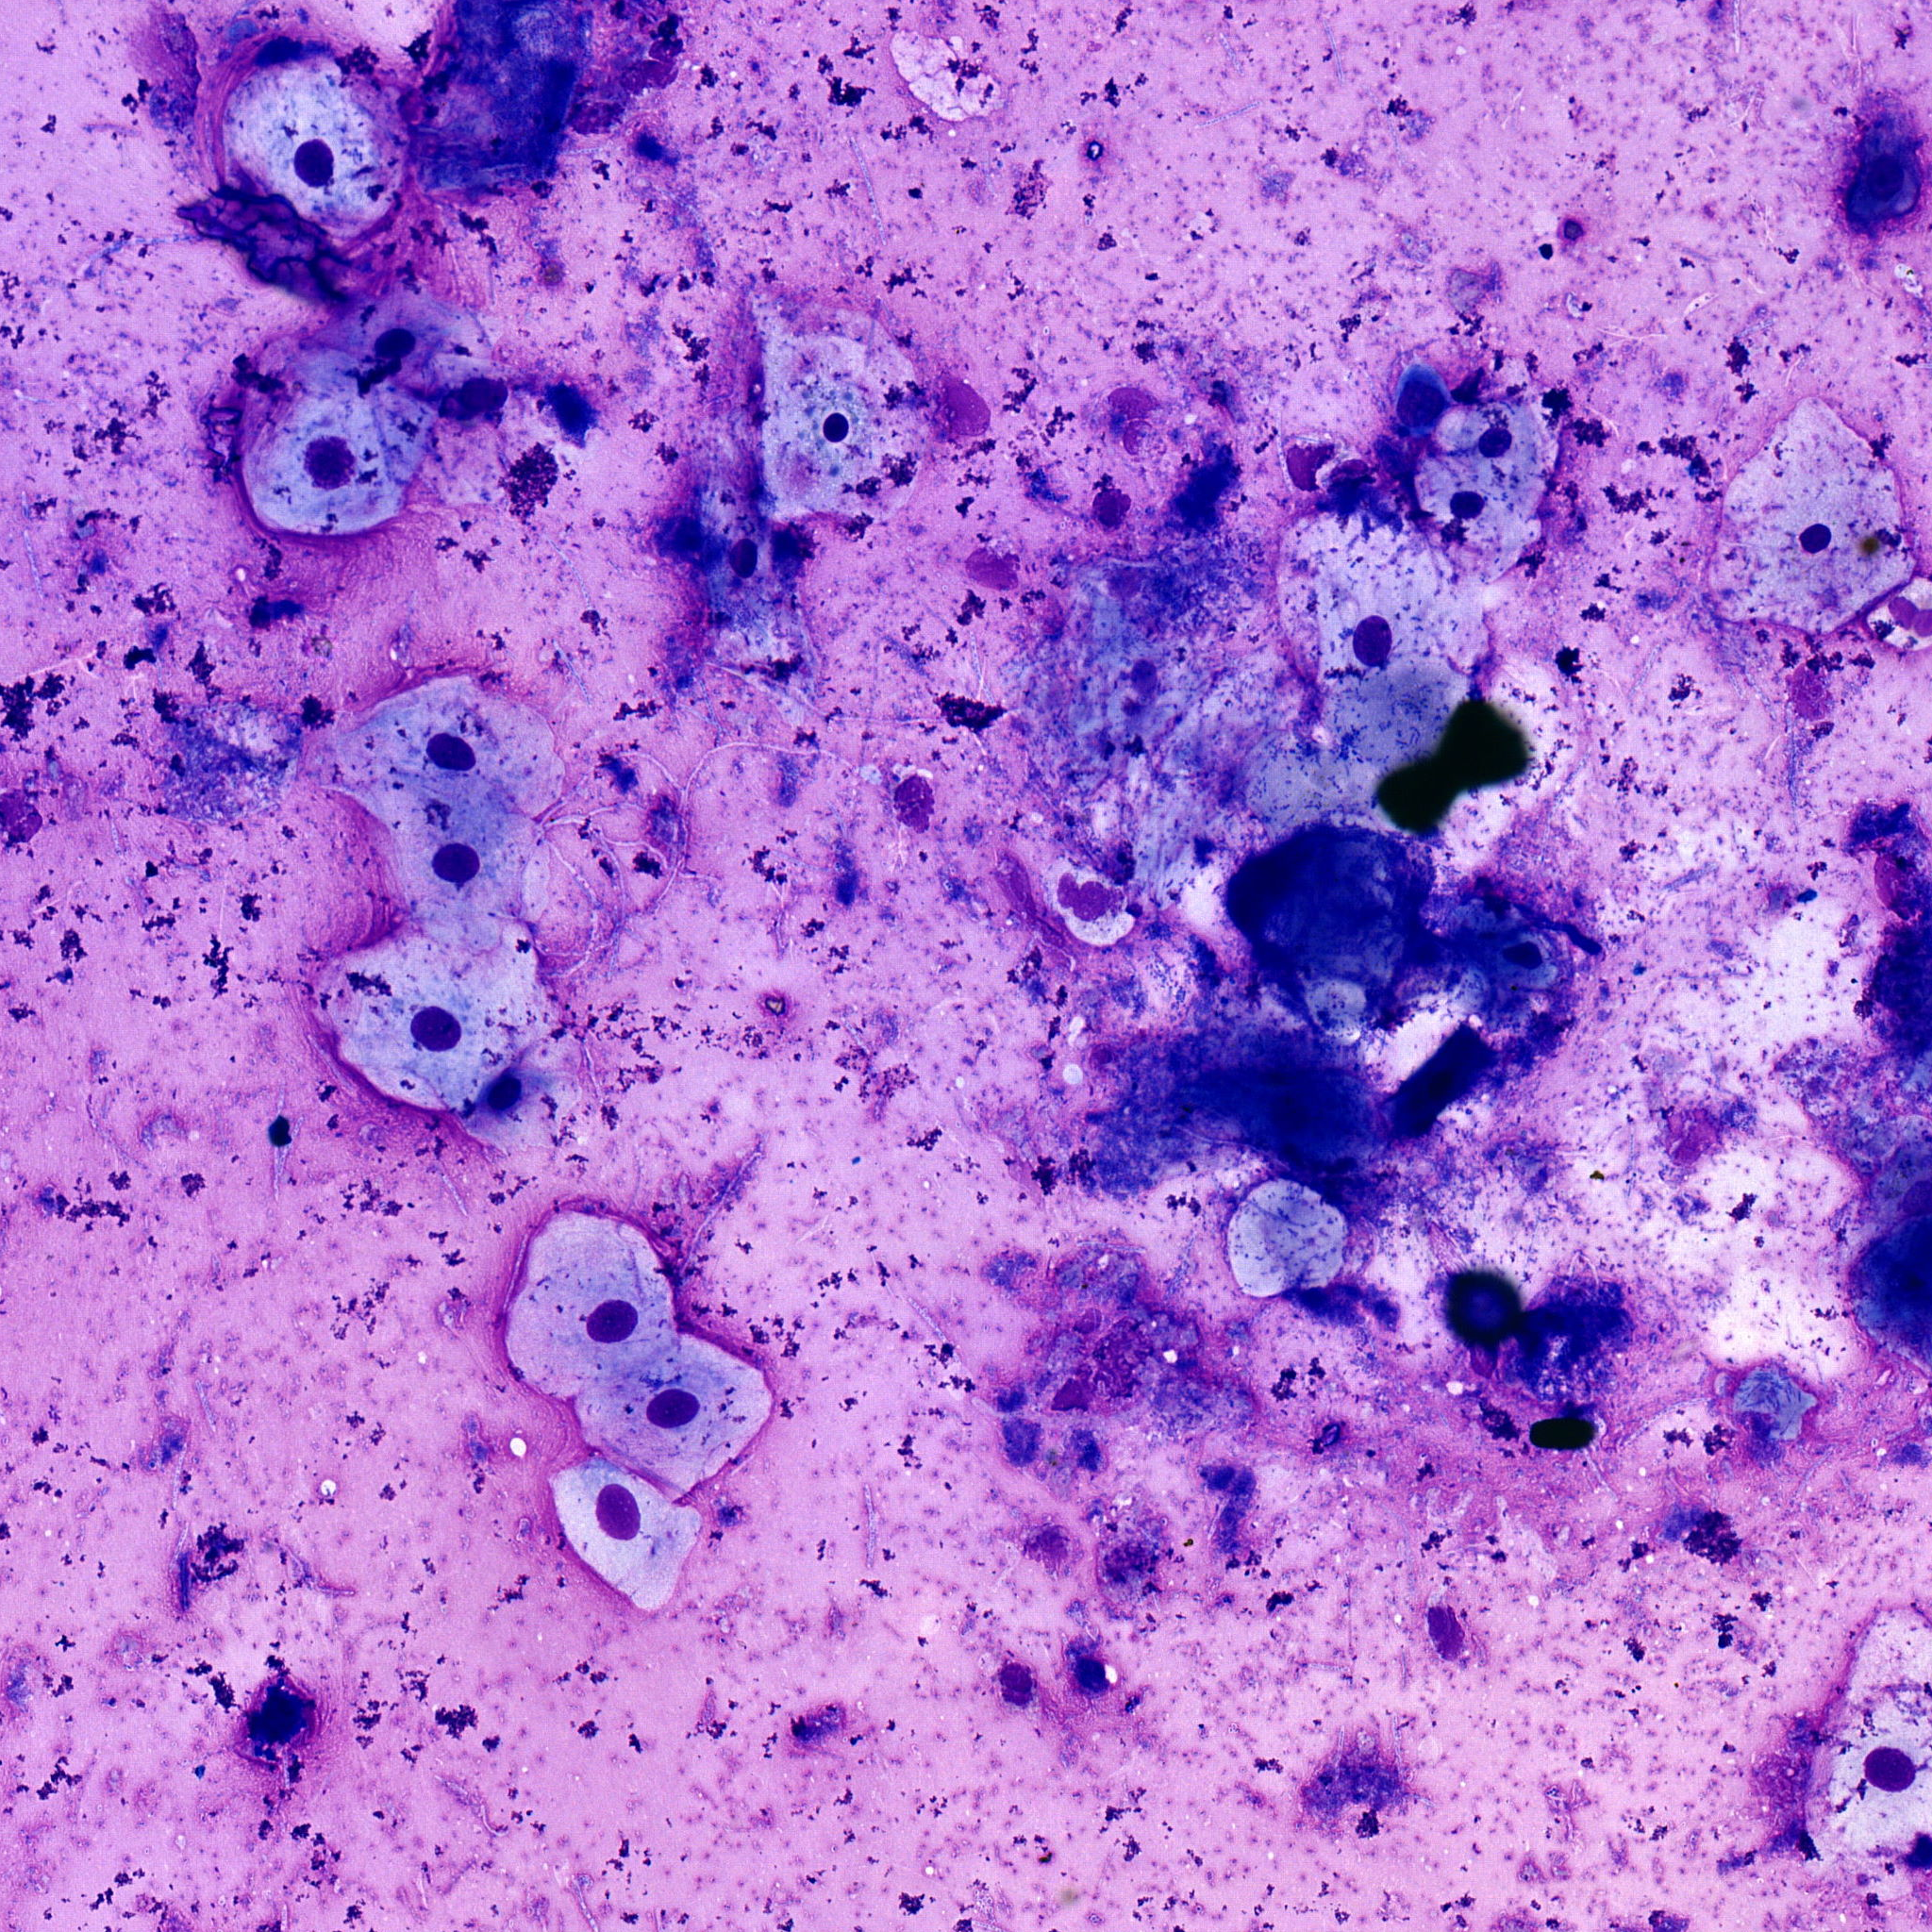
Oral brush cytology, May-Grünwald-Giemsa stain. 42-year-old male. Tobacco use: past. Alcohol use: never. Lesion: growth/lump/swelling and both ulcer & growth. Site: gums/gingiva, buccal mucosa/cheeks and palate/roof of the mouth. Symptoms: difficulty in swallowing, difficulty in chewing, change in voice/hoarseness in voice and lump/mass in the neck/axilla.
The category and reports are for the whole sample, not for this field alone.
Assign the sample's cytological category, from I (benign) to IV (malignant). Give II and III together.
Category II or III: changes from mild to suspicious, short of a definite malignant diagnosis.
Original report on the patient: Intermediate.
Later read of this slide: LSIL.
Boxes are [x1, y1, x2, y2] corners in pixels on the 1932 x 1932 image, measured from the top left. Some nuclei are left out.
Nuclei: [293, 139, 333, 187]; [374, 327, 415, 358]; [823, 412, 848, 441]; [1478, 427, 1511, 457]; [304, 437, 355, 489]; [1449, 491, 1485, 521]; [1799, 524, 1831, 553]; [1353, 615, 1391, 668]; [425, 733, 475, 770]; [432, 843, 479, 889]; [1502, 942, 1541, 969]; [410, 1006, 460, 1051]; [1272, 1099, 1307, 1129]; [582, 1300, 637, 1342]; [646, 1389, 698, 1428]; [595, 1484, 640, 1540]; [1862, 1746, 1916, 1794]